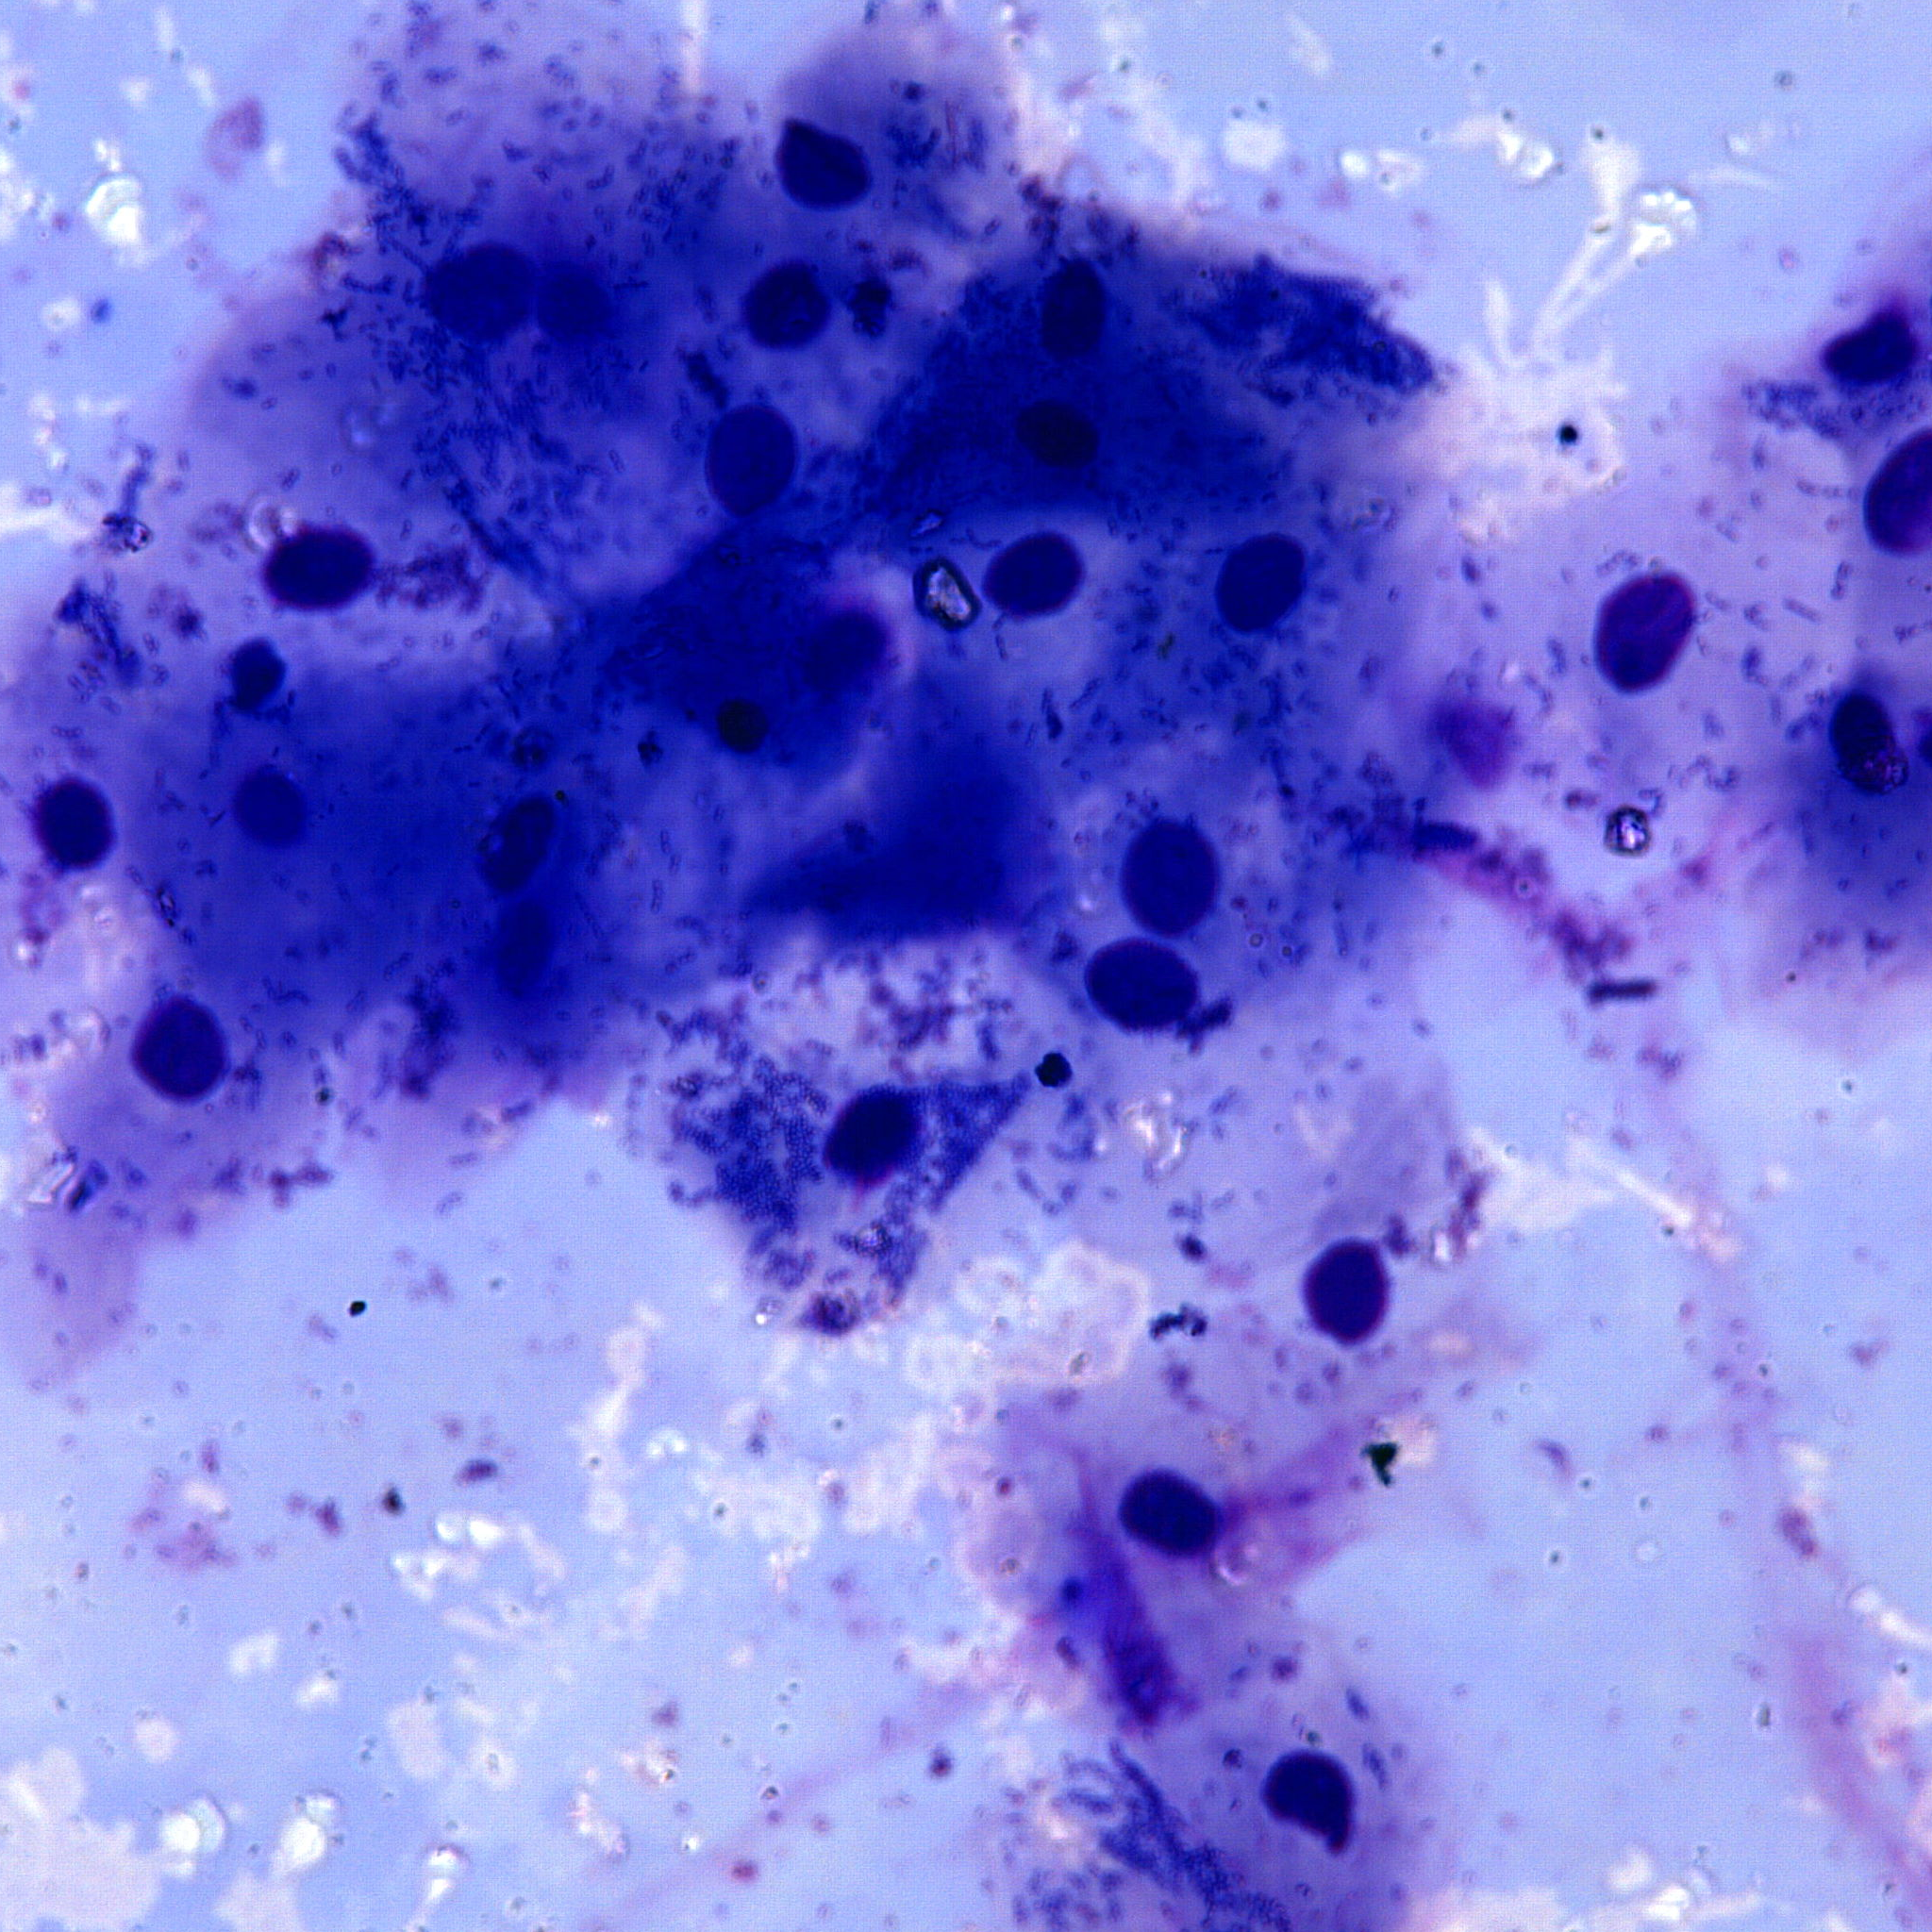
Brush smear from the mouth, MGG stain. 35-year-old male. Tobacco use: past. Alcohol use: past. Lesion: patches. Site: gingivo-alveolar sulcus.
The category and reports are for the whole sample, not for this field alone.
The sample was graded category II or III on a scale from I to IV: changes from mild to suspicious, short of a definite malignant diagnosis.
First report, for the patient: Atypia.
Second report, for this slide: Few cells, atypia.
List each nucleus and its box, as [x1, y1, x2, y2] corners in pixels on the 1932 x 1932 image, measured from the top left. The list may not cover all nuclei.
Nuclei: [129, 993, 228, 1103]; [1302, 1238, 1391, 1345]; [1119, 1469, 1224, 1557]